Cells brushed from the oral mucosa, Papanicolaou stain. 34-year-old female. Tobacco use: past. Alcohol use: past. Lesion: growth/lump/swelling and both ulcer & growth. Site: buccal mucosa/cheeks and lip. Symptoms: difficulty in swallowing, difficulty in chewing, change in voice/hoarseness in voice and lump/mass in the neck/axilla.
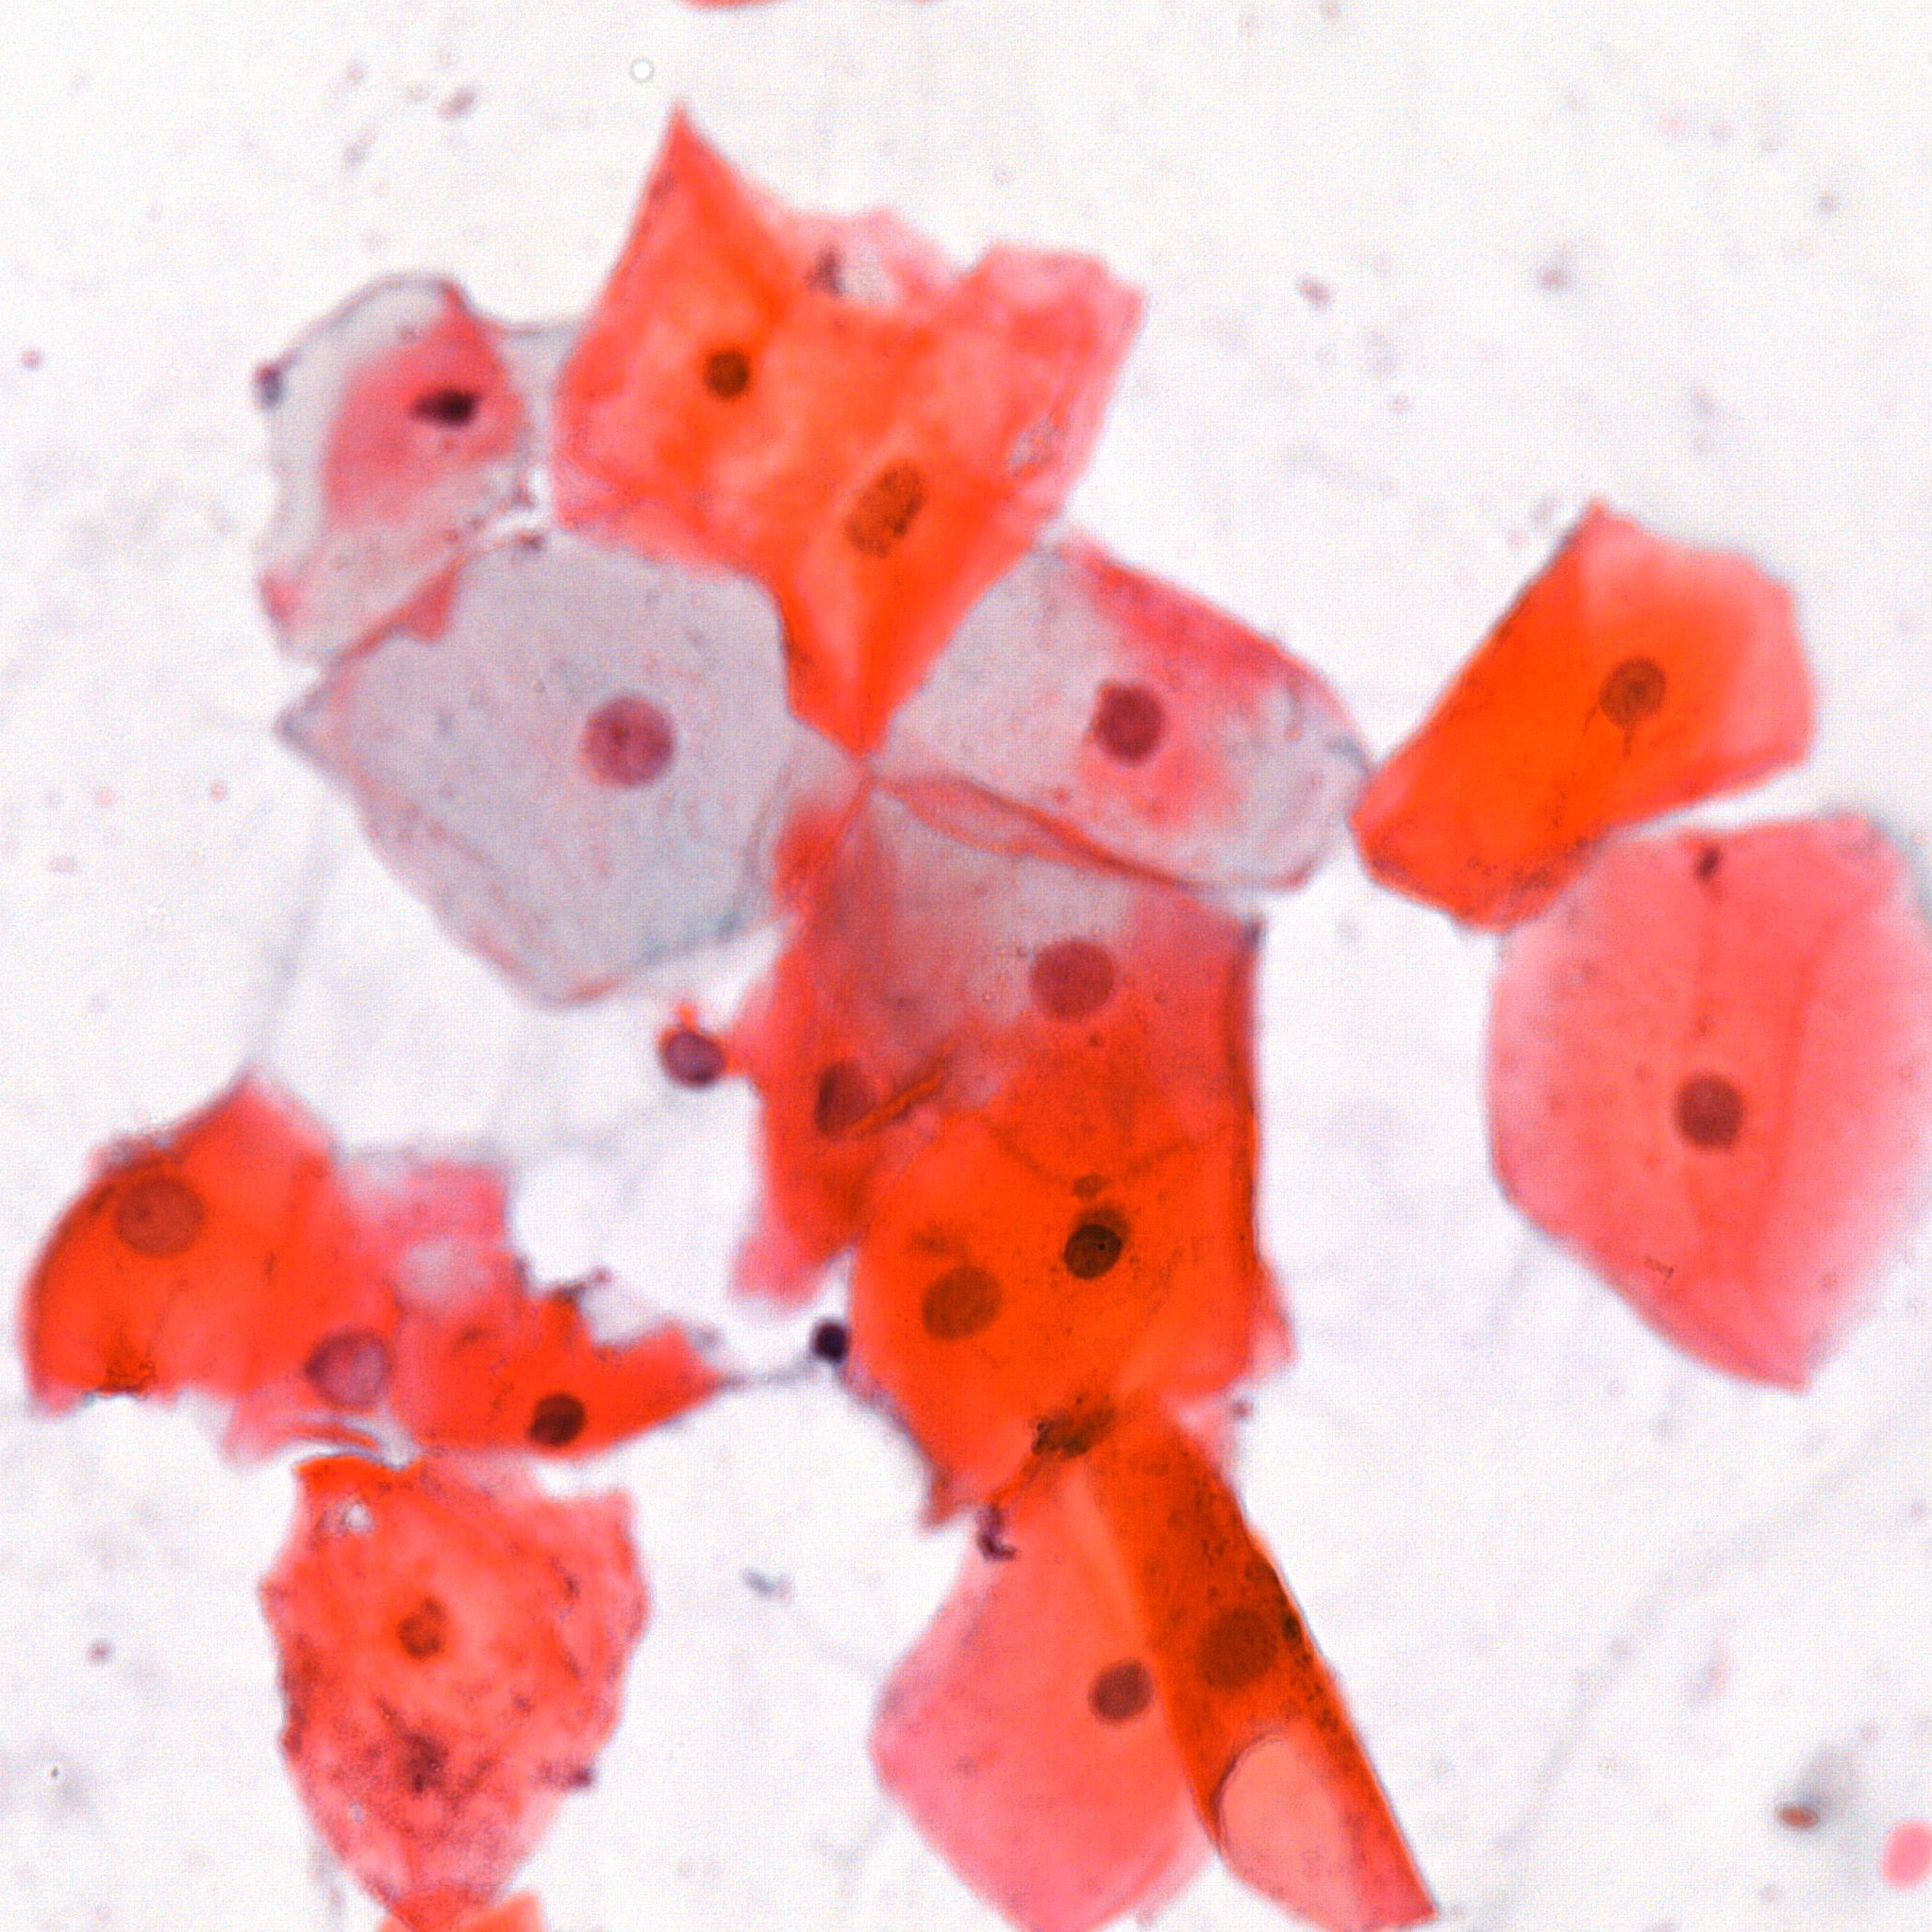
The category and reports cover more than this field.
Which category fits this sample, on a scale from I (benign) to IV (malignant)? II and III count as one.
Category I: benign squamous cells without atypia.
First report, for the patient: Normal.
Second report, for this slide: Normal, not good stain.
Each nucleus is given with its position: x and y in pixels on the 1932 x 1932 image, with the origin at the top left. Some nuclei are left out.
Nuclei: x=726, y=374; x=448, y=407; x=885, y=513; x=1632, y=692; x=1127, y=724; x=625, y=745; x=1072, y=982; x=842, y=1099; x=1713, y=1109; x=159, y=1215; x=1091, y=1251; x=960, y=1301; x=348, y=1369; x=558, y=1418; x=424, y=1627; x=1235, y=1649; x=1121, y=1690